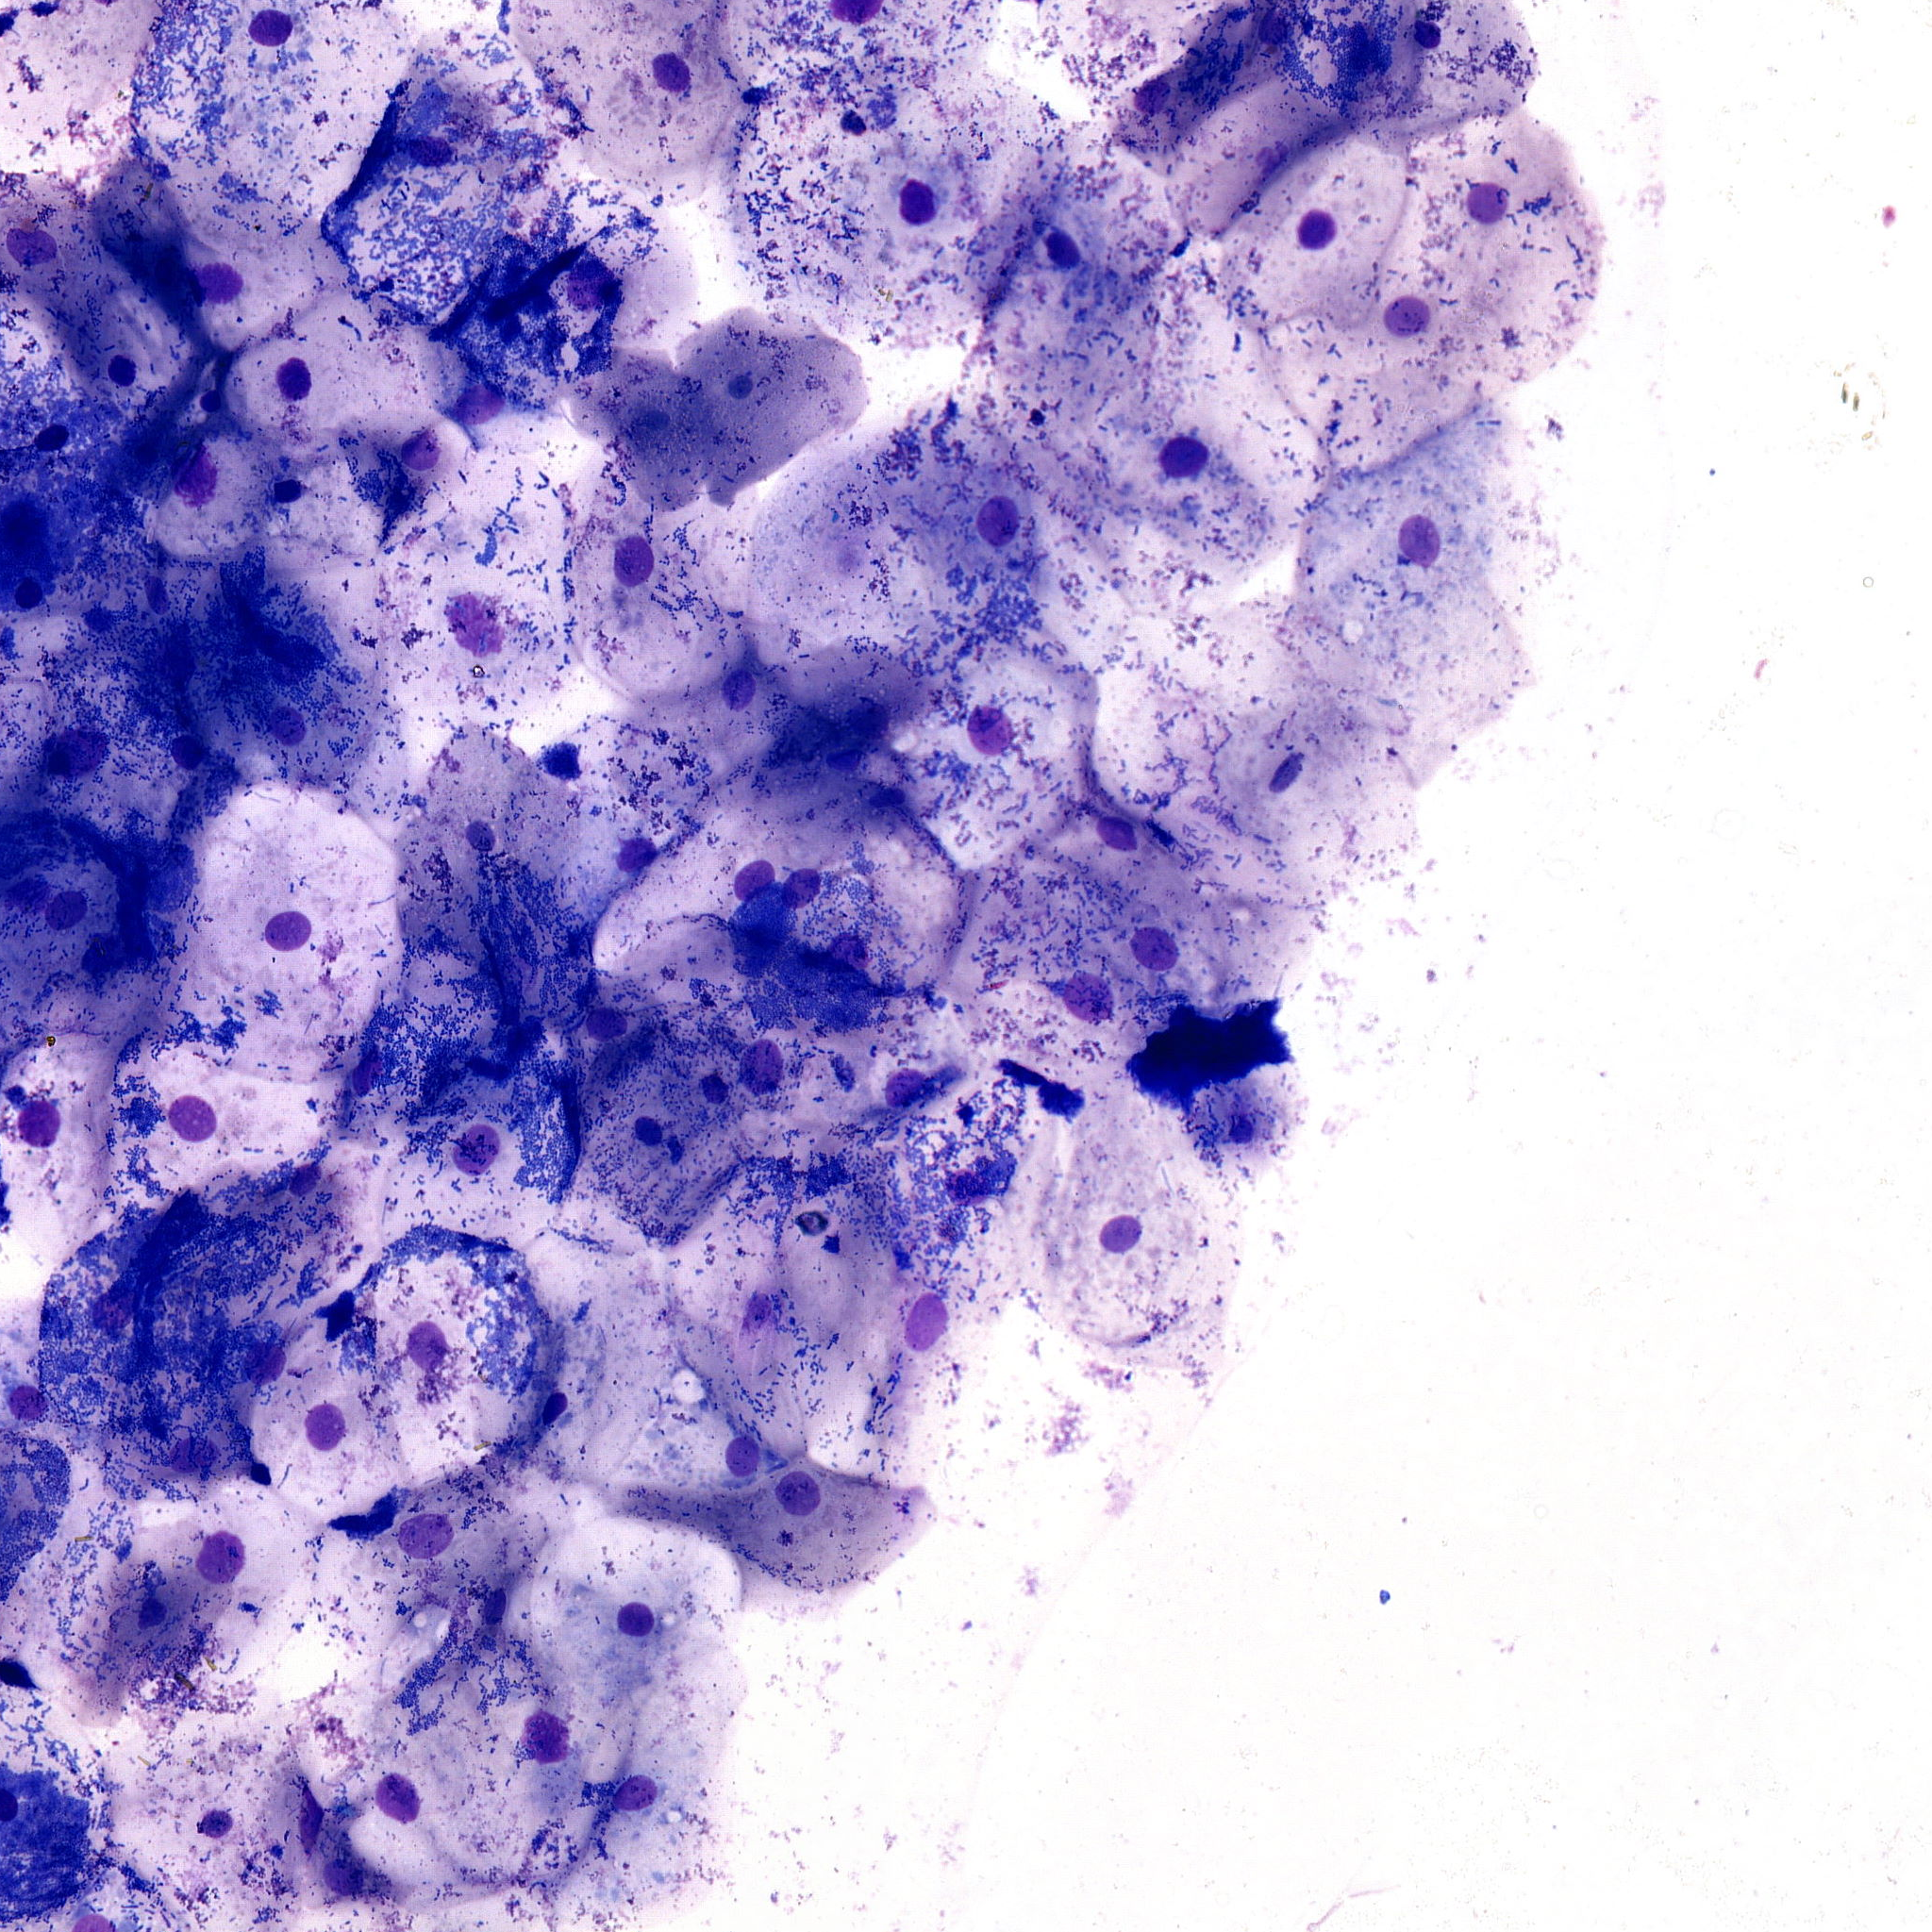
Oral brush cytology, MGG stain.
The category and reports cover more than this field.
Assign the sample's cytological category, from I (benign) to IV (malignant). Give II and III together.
Category I: benign squamous cells without atypia.
Original report on the patient: Normal.
Later read of this slide: NILM.
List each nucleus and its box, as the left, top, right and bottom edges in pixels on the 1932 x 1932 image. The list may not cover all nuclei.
Nuclei: left=249, top=9, right=292, bottom=46; left=1414, top=22, right=1441, bottom=49; left=652, top=54, right=689, bottom=91; left=1133, top=82, right=1172, bottom=112; left=901, top=181, right=933, bottom=225; left=1468, top=183, right=1507, bottom=223; left=1297, top=209, right=1335, bottom=250; left=8, top=228, right=57, bottom=264; left=1044, top=232, right=1079, bottom=269; left=196, top=264, right=243, bottom=302; left=1383, top=295, right=1428, bottom=336; left=108, top=357, right=136, bottom=386; left=277, top=358, right=311, bottom=400; left=727, top=376, right=753, bottom=398; left=200, top=391, right=221, bottom=412; left=458, top=385, right=502, bottom=424; left=645, top=409, right=668, bottom=430; left=34, top=425, right=68, bottom=450; left=404, top=436, right=439, bottom=470; left=1159, top=436, right=1207, bottom=478; left=977, top=497, right=1018, bottom=544; left=1399, top=515, right=1440, bottom=568; left=614, top=536, right=653, bottom=584; left=15, top=582, right=42, bottom=608; left=447, top=596, right=503, bottom=656; left=724, top=671, right=754, bottom=709; left=269, top=707, right=305, bottom=743; left=966, top=705, right=1015, bottom=756; left=171, top=736, right=203, bottom=769; left=465, top=823, right=494, bottom=851; left=618, top=839, right=657, bottom=871; left=734, top=859, right=775, bottom=899; left=782, top=867, right=821, bottom=908; left=46, top=893, right=88, bottom=929; left=265, top=911, right=311, bottom=951; left=1128, top=925, right=1177, bottom=972; left=1063, top=974, right=1111, bottom=1021; left=587, top=1010, right=625, bottom=1041; left=741, top=1040, right=782, bottom=1095; left=704, top=1075, right=727, bottom=1103; left=168, top=1095, right=217, bottom=1141; left=18, top=1101, right=60, bottom=1146; left=636, top=1118, right=662, bottom=1143; left=452, top=1124, right=500, bottom=1174; left=1101, top=1216, right=1141, bottom=1252; left=906, top=1293, right=946, bottom=1349; left=408, top=1321, right=444, bottom=1369; left=245, top=1344, right=286, bottom=1384; left=9, top=1385, right=47, bottom=1418; left=305, top=1405, right=345, bottom=1451; left=725, top=1437, right=758, bottom=1477; left=777, top=1472, right=820, bottom=1514; left=399, top=1513, right=452, bottom=1557; left=196, top=1531, right=244, bottom=1585; left=139, top=1599, right=167, bottom=1628; left=618, top=1603, right=654, bottom=1637; left=523, top=1712, right=570, bottom=1761; left=614, top=1774, right=657, bottom=1810; left=375, top=1773, right=421, bottom=1823; left=0, top=1789, right=17, bottom=1821; left=202, top=1811, right=231, bottom=1839